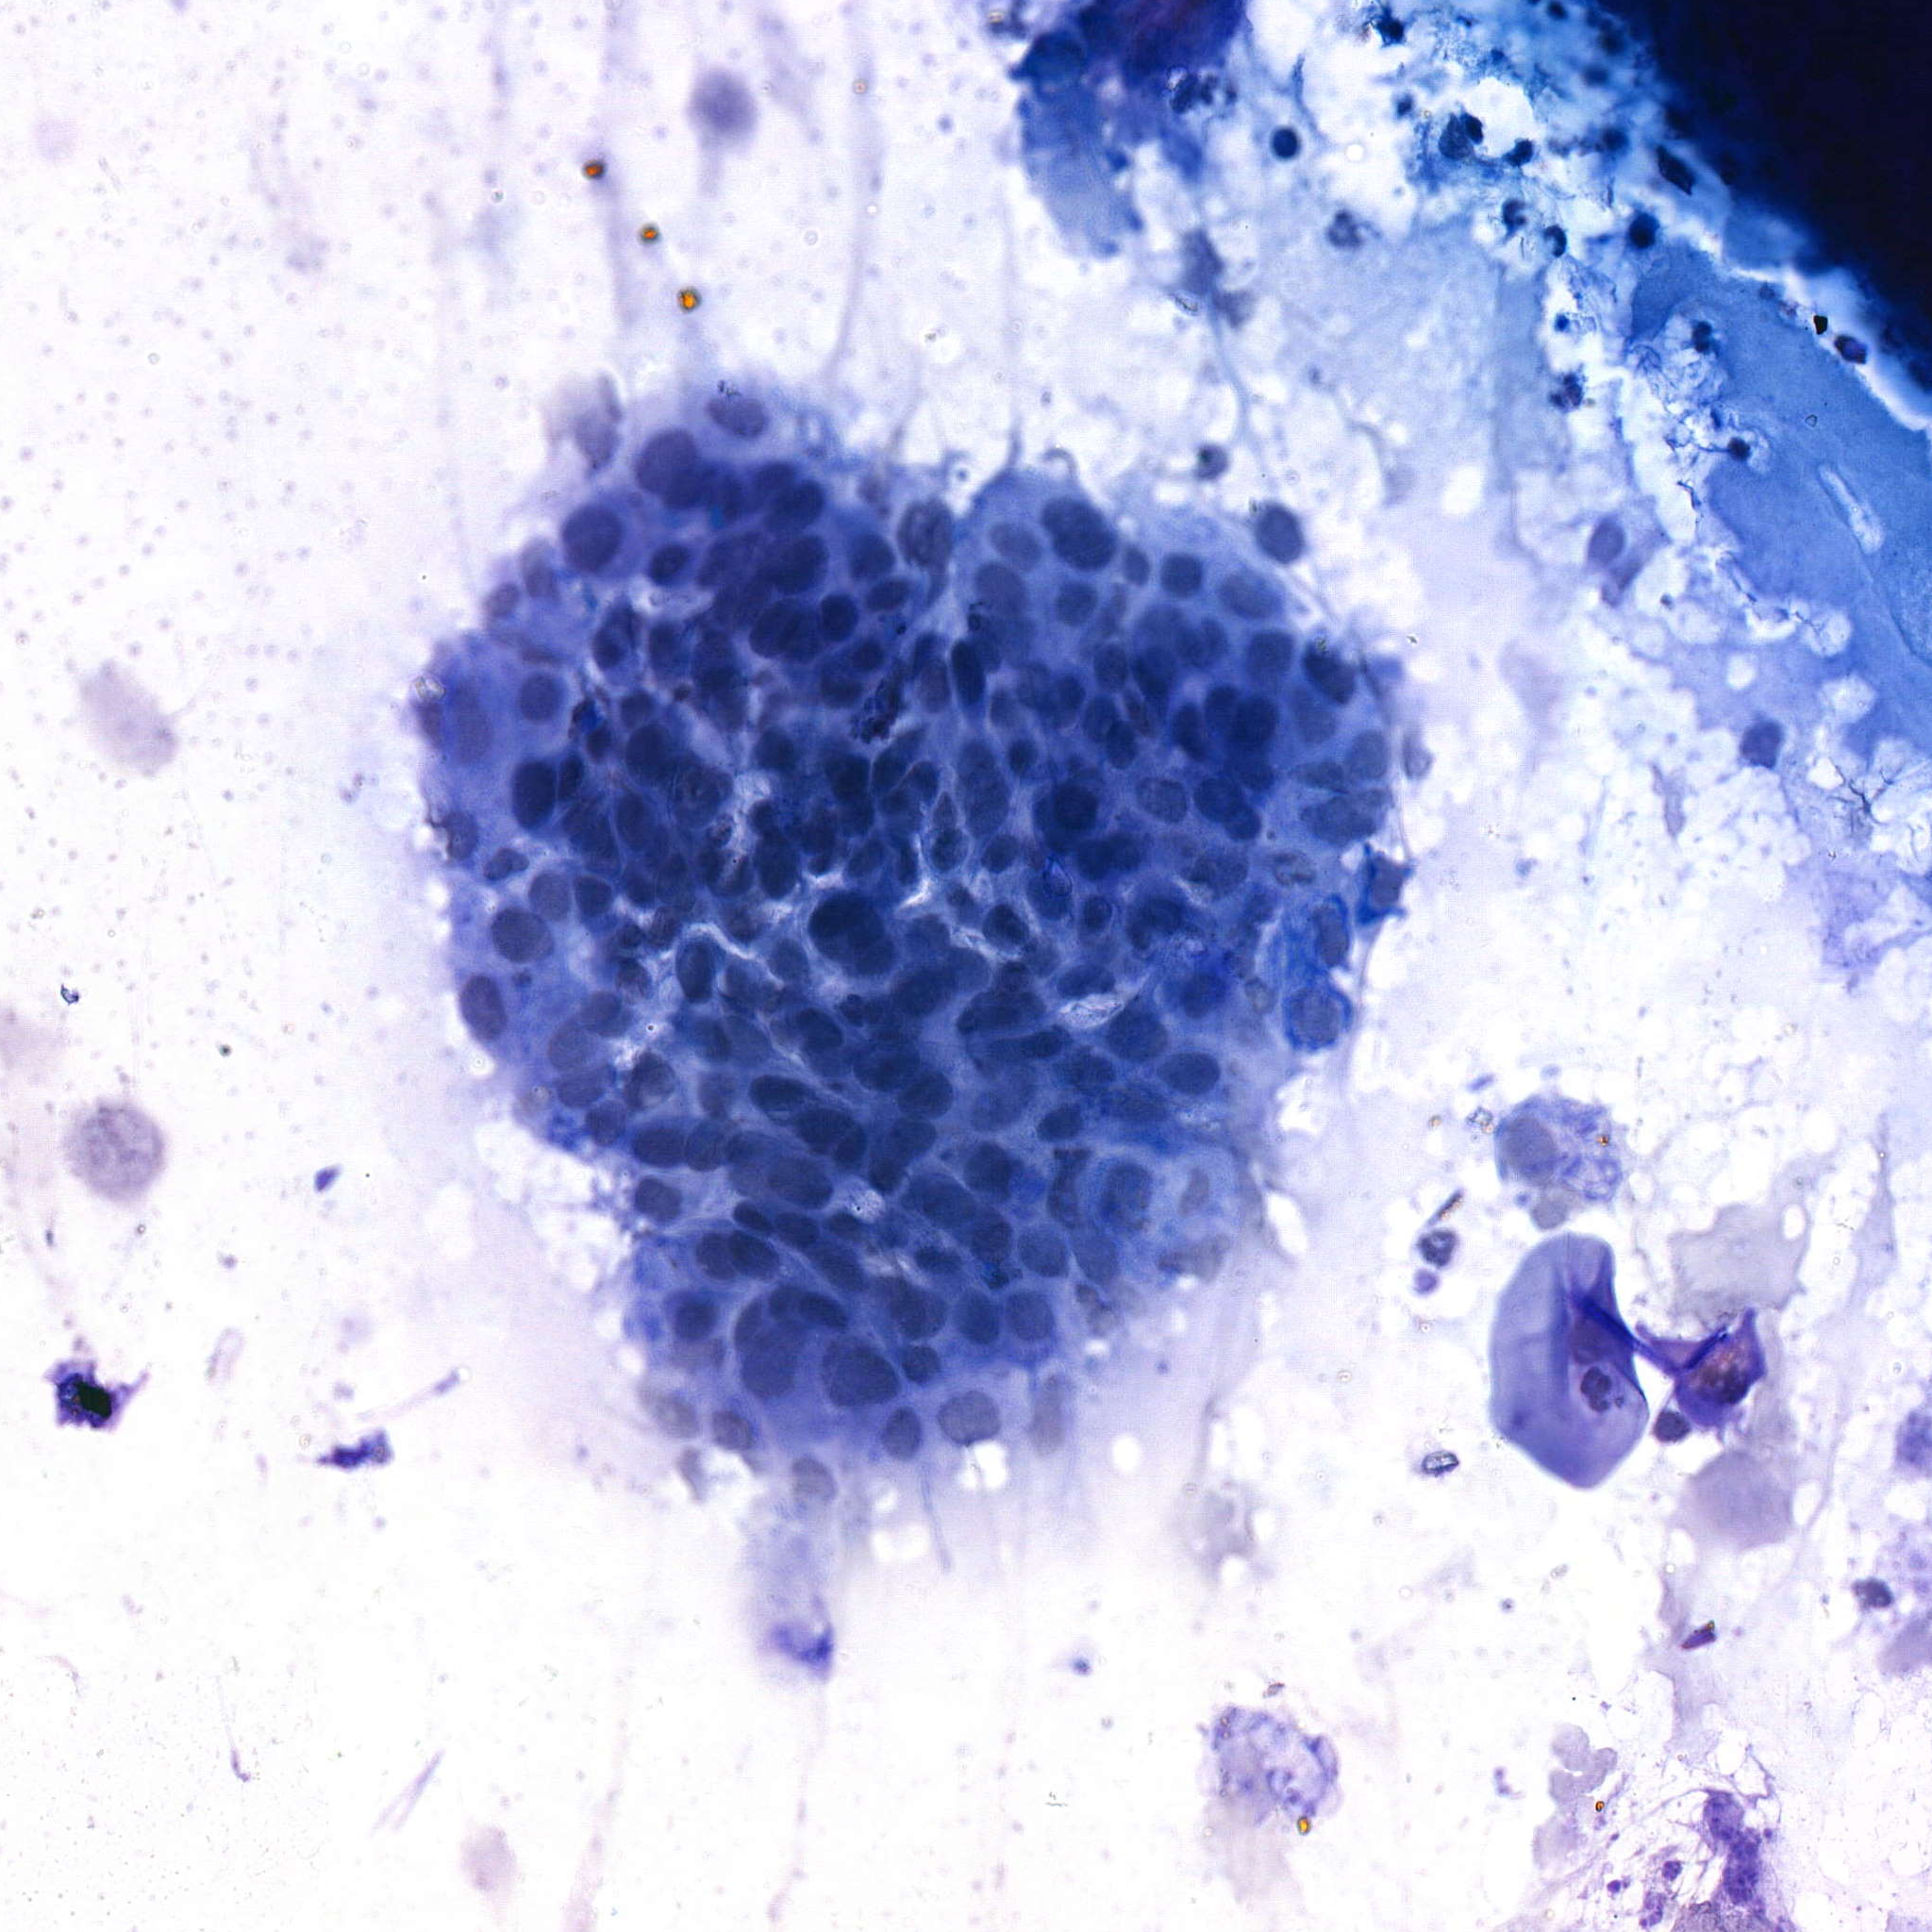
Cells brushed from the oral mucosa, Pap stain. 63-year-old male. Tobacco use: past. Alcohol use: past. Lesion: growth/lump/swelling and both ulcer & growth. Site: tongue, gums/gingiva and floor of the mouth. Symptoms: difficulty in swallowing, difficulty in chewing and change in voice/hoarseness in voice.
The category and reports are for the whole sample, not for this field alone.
The sample was graded category IV on a scale from I to IV: malignant cells.
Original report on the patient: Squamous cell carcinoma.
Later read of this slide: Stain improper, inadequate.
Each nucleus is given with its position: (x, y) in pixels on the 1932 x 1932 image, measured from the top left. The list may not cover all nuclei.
Nuclei: (666, 460); (795, 506); (927, 533); (596, 535); (1080, 535); (873, 555); (670, 563); (805, 565); (1182, 575); (1002, 587); (1251, 594); (889, 596); (1077, 603); (839, 617); (777, 628); (1267, 662); (1111, 667); (969, 674); (1328, 677); (541, 698); (651, 755); (849, 776); (545, 792); (1162, 799); (1068, 811); (1001, 853); (593, 897); (847, 920); (521, 935); (700, 968); (483, 1009); (1189, 1074); (926, 1095); (1061, 1122); (987, 1168); (799, 1184); (657, 1201); (1044, 1253); (754, 1256); (1029, 1324); (922, 1365); (866, 1379); (968, 1417); (901, 1433)